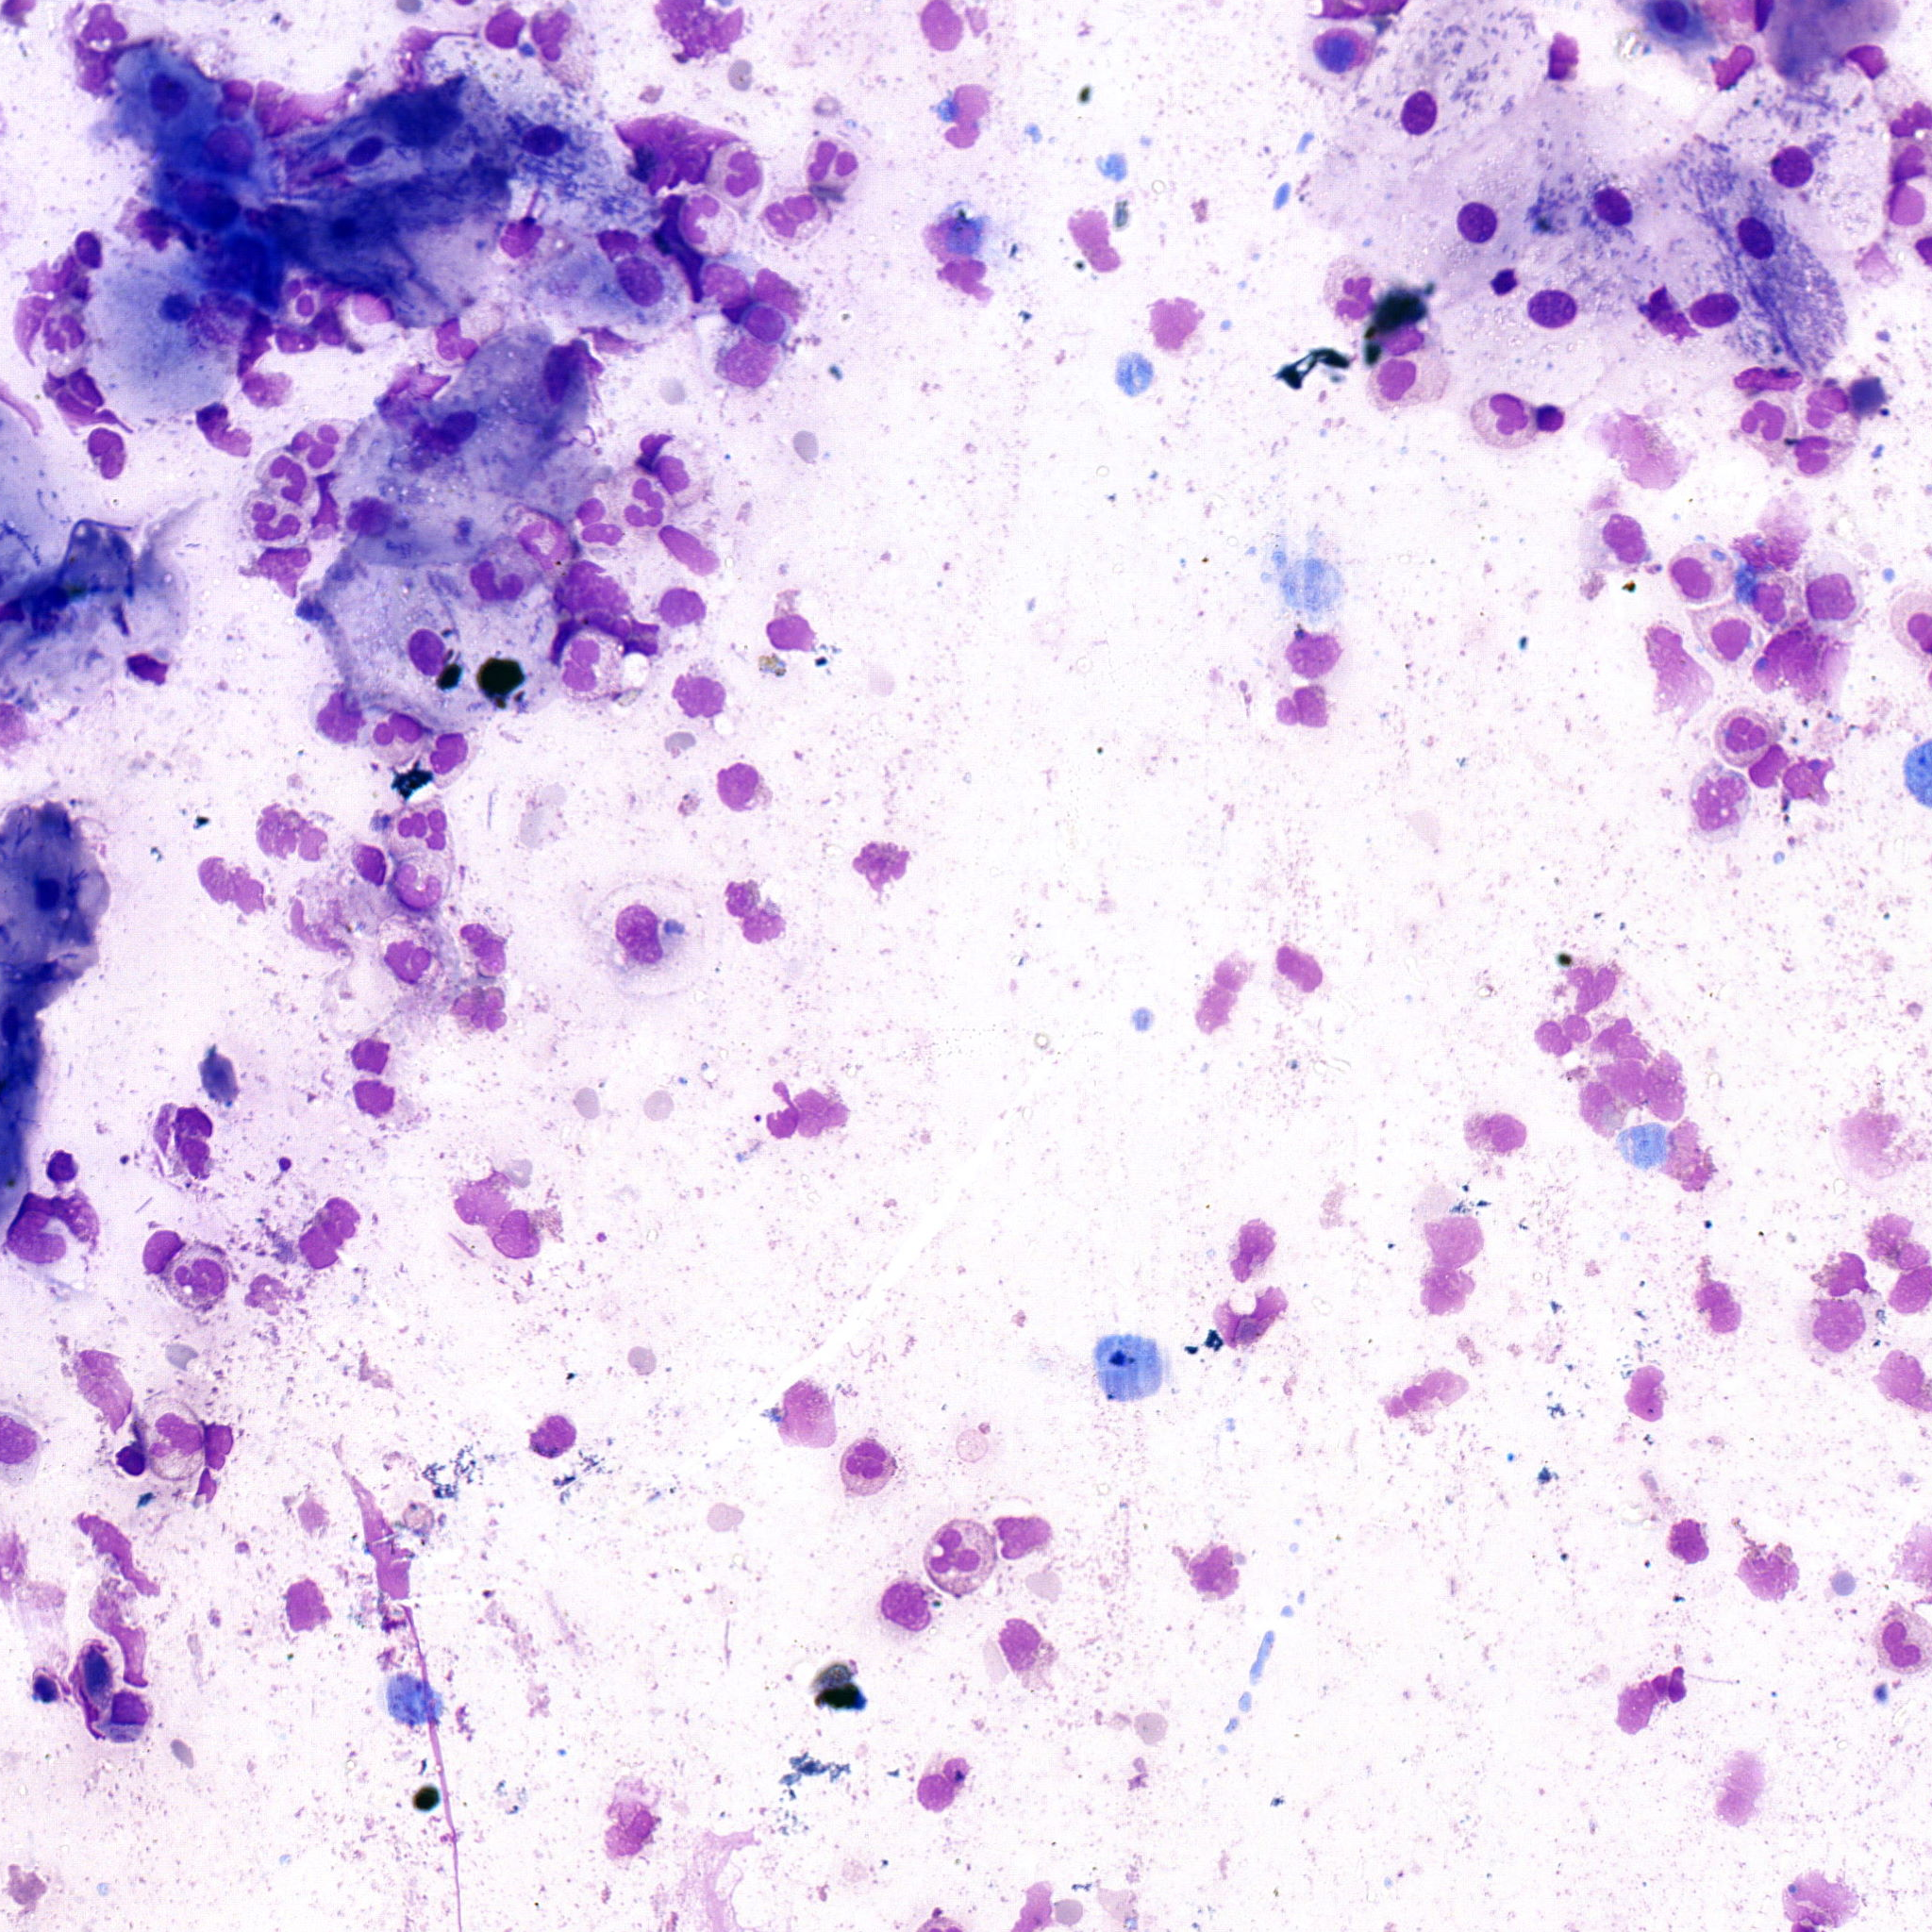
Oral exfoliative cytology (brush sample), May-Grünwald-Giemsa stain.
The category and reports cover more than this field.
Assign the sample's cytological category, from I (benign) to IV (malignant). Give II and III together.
Category II or III: changes from mild to suspicious, short of a definite malignant diagnosis.
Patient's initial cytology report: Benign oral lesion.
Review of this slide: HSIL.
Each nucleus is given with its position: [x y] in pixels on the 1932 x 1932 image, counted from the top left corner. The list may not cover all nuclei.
Nuclei: [169 98]; [365 151]; [177 307]; [561 374]; [456 426]; [49 894]